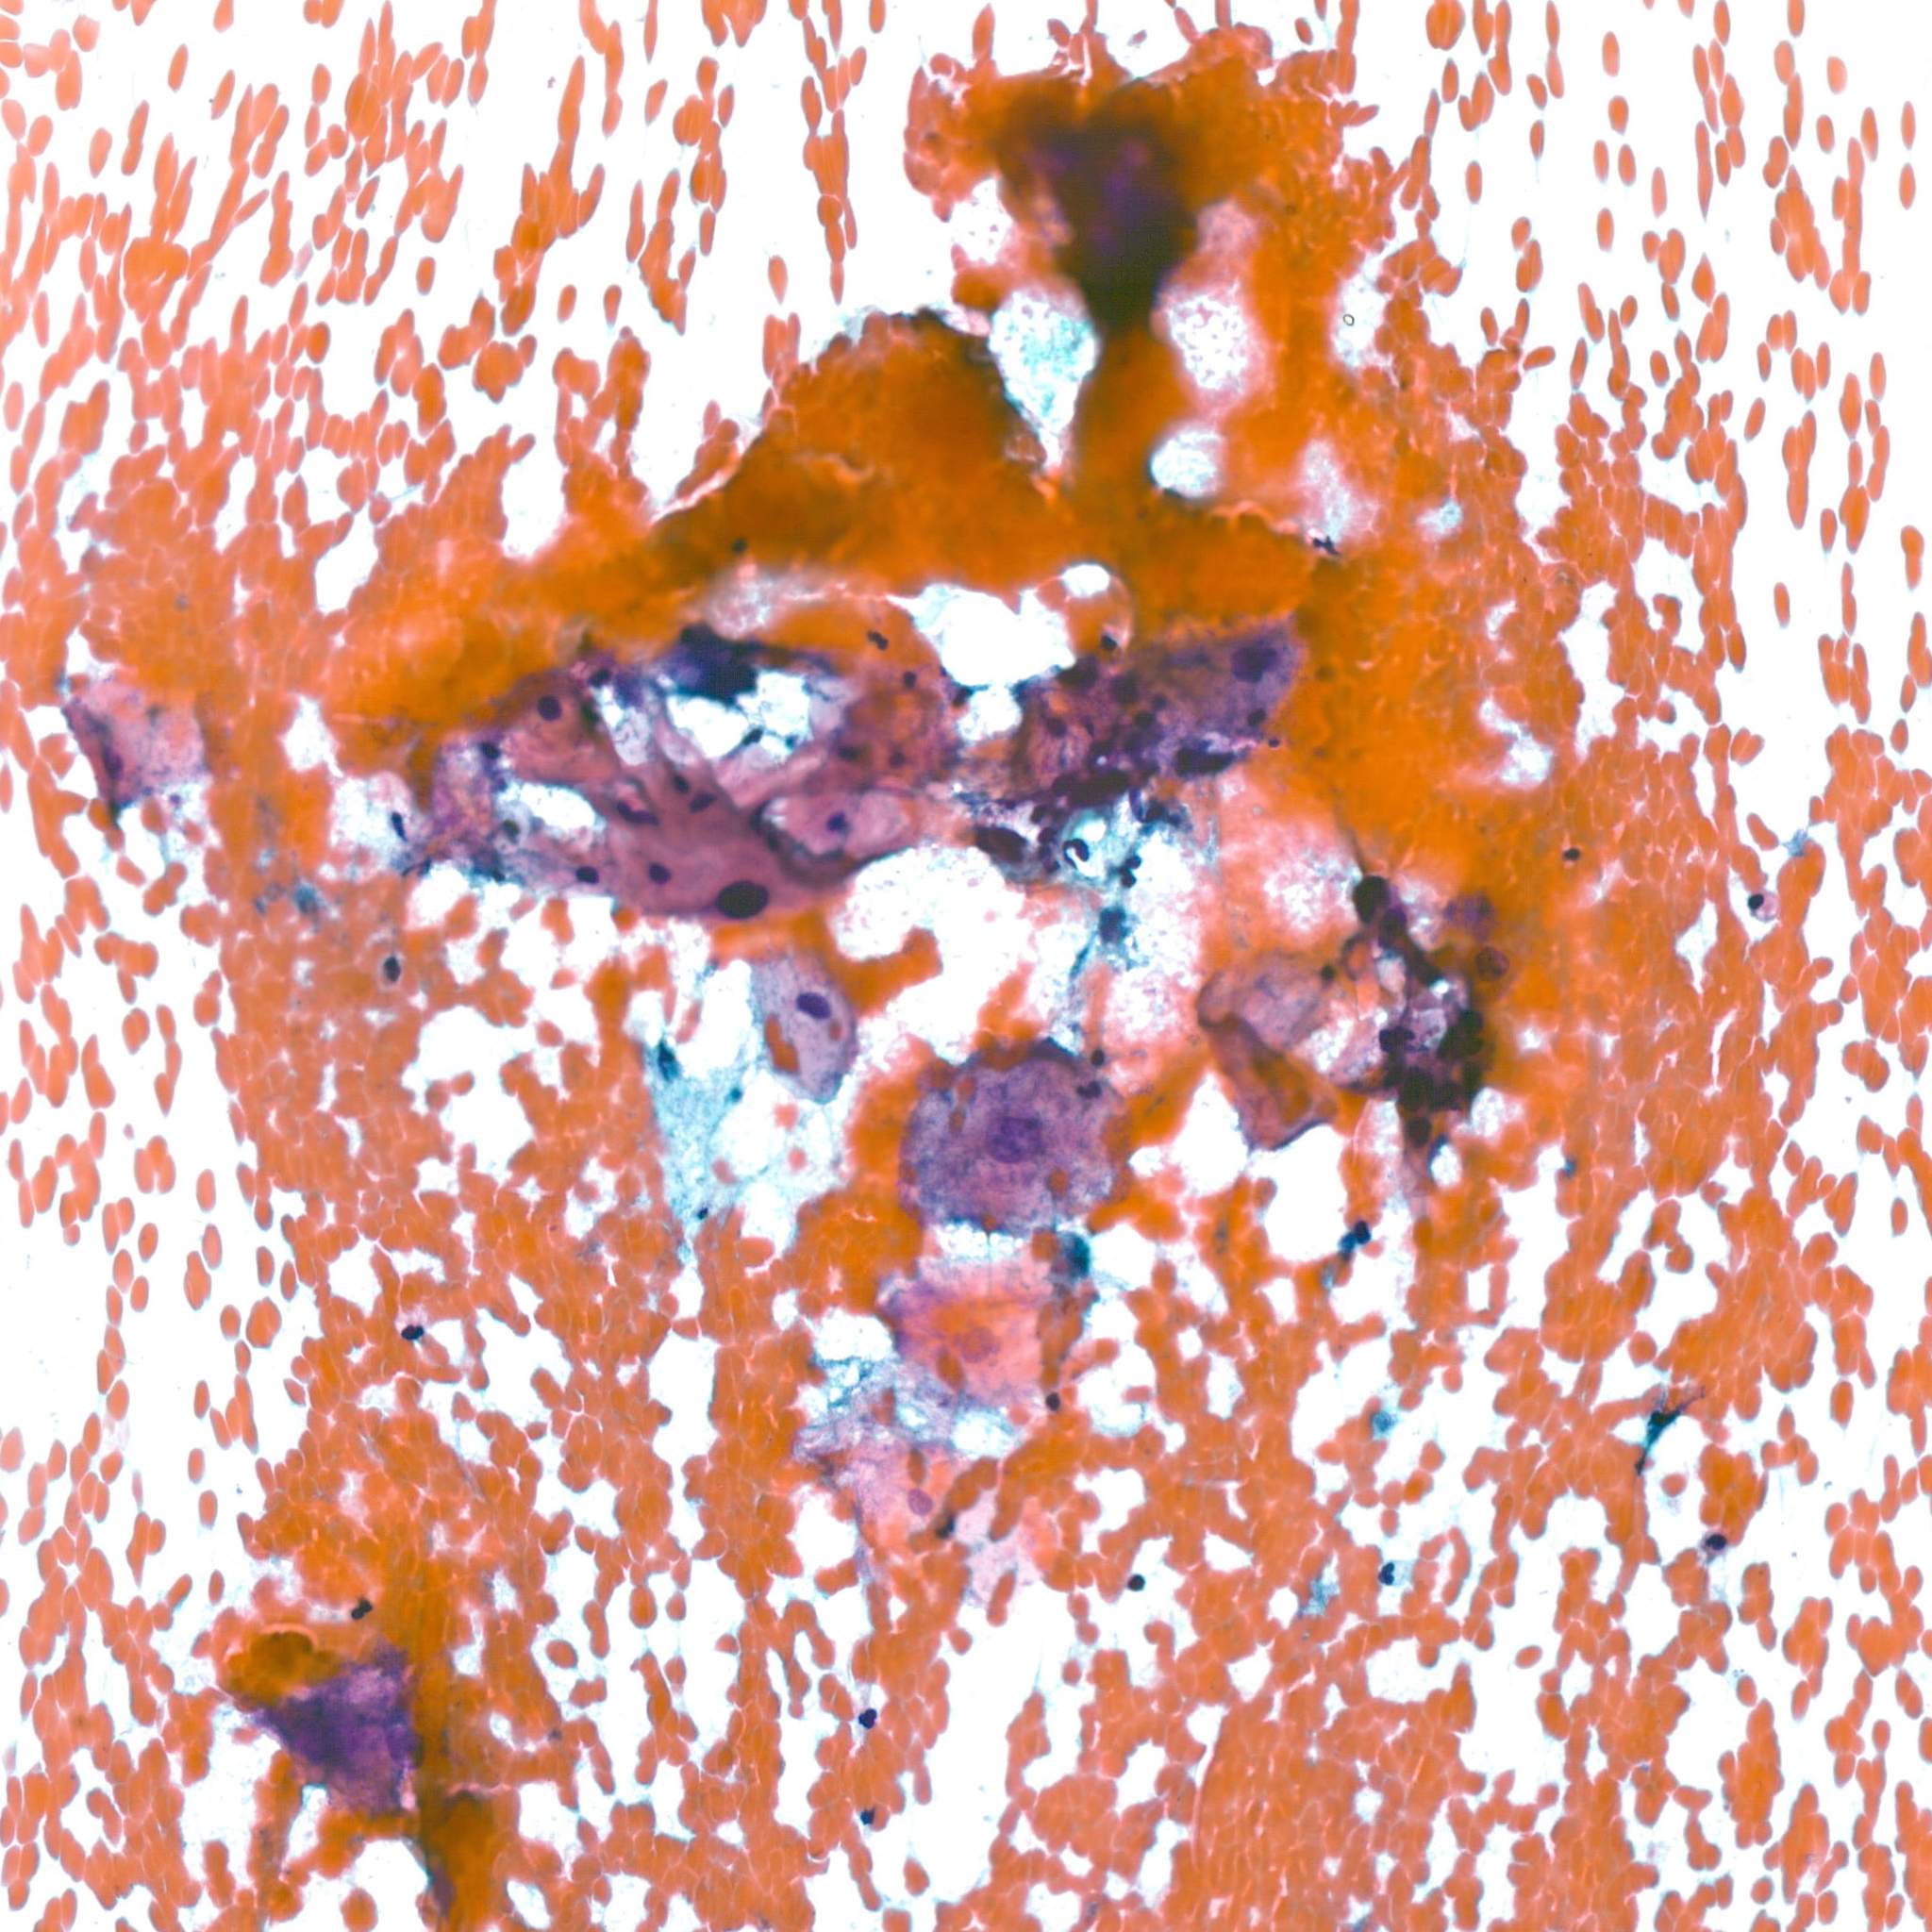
Cells brushed from the oral mucosa, Pap stain.
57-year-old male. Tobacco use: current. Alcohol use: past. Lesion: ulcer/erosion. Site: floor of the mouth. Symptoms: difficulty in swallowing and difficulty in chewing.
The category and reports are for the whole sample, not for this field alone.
The sample was graded category II or III on a scale from I to IV: changes from mild to suspicious, short of a definite malignant diagnosis.
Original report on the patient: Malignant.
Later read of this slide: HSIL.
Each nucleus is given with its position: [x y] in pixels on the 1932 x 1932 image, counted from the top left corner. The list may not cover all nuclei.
Nuclei: [1249 667]; [1080 675]; [549 708]; [113 766]; [741 899]; [813 1005]; [1010 1139]; [798 1159]; [724 1171]